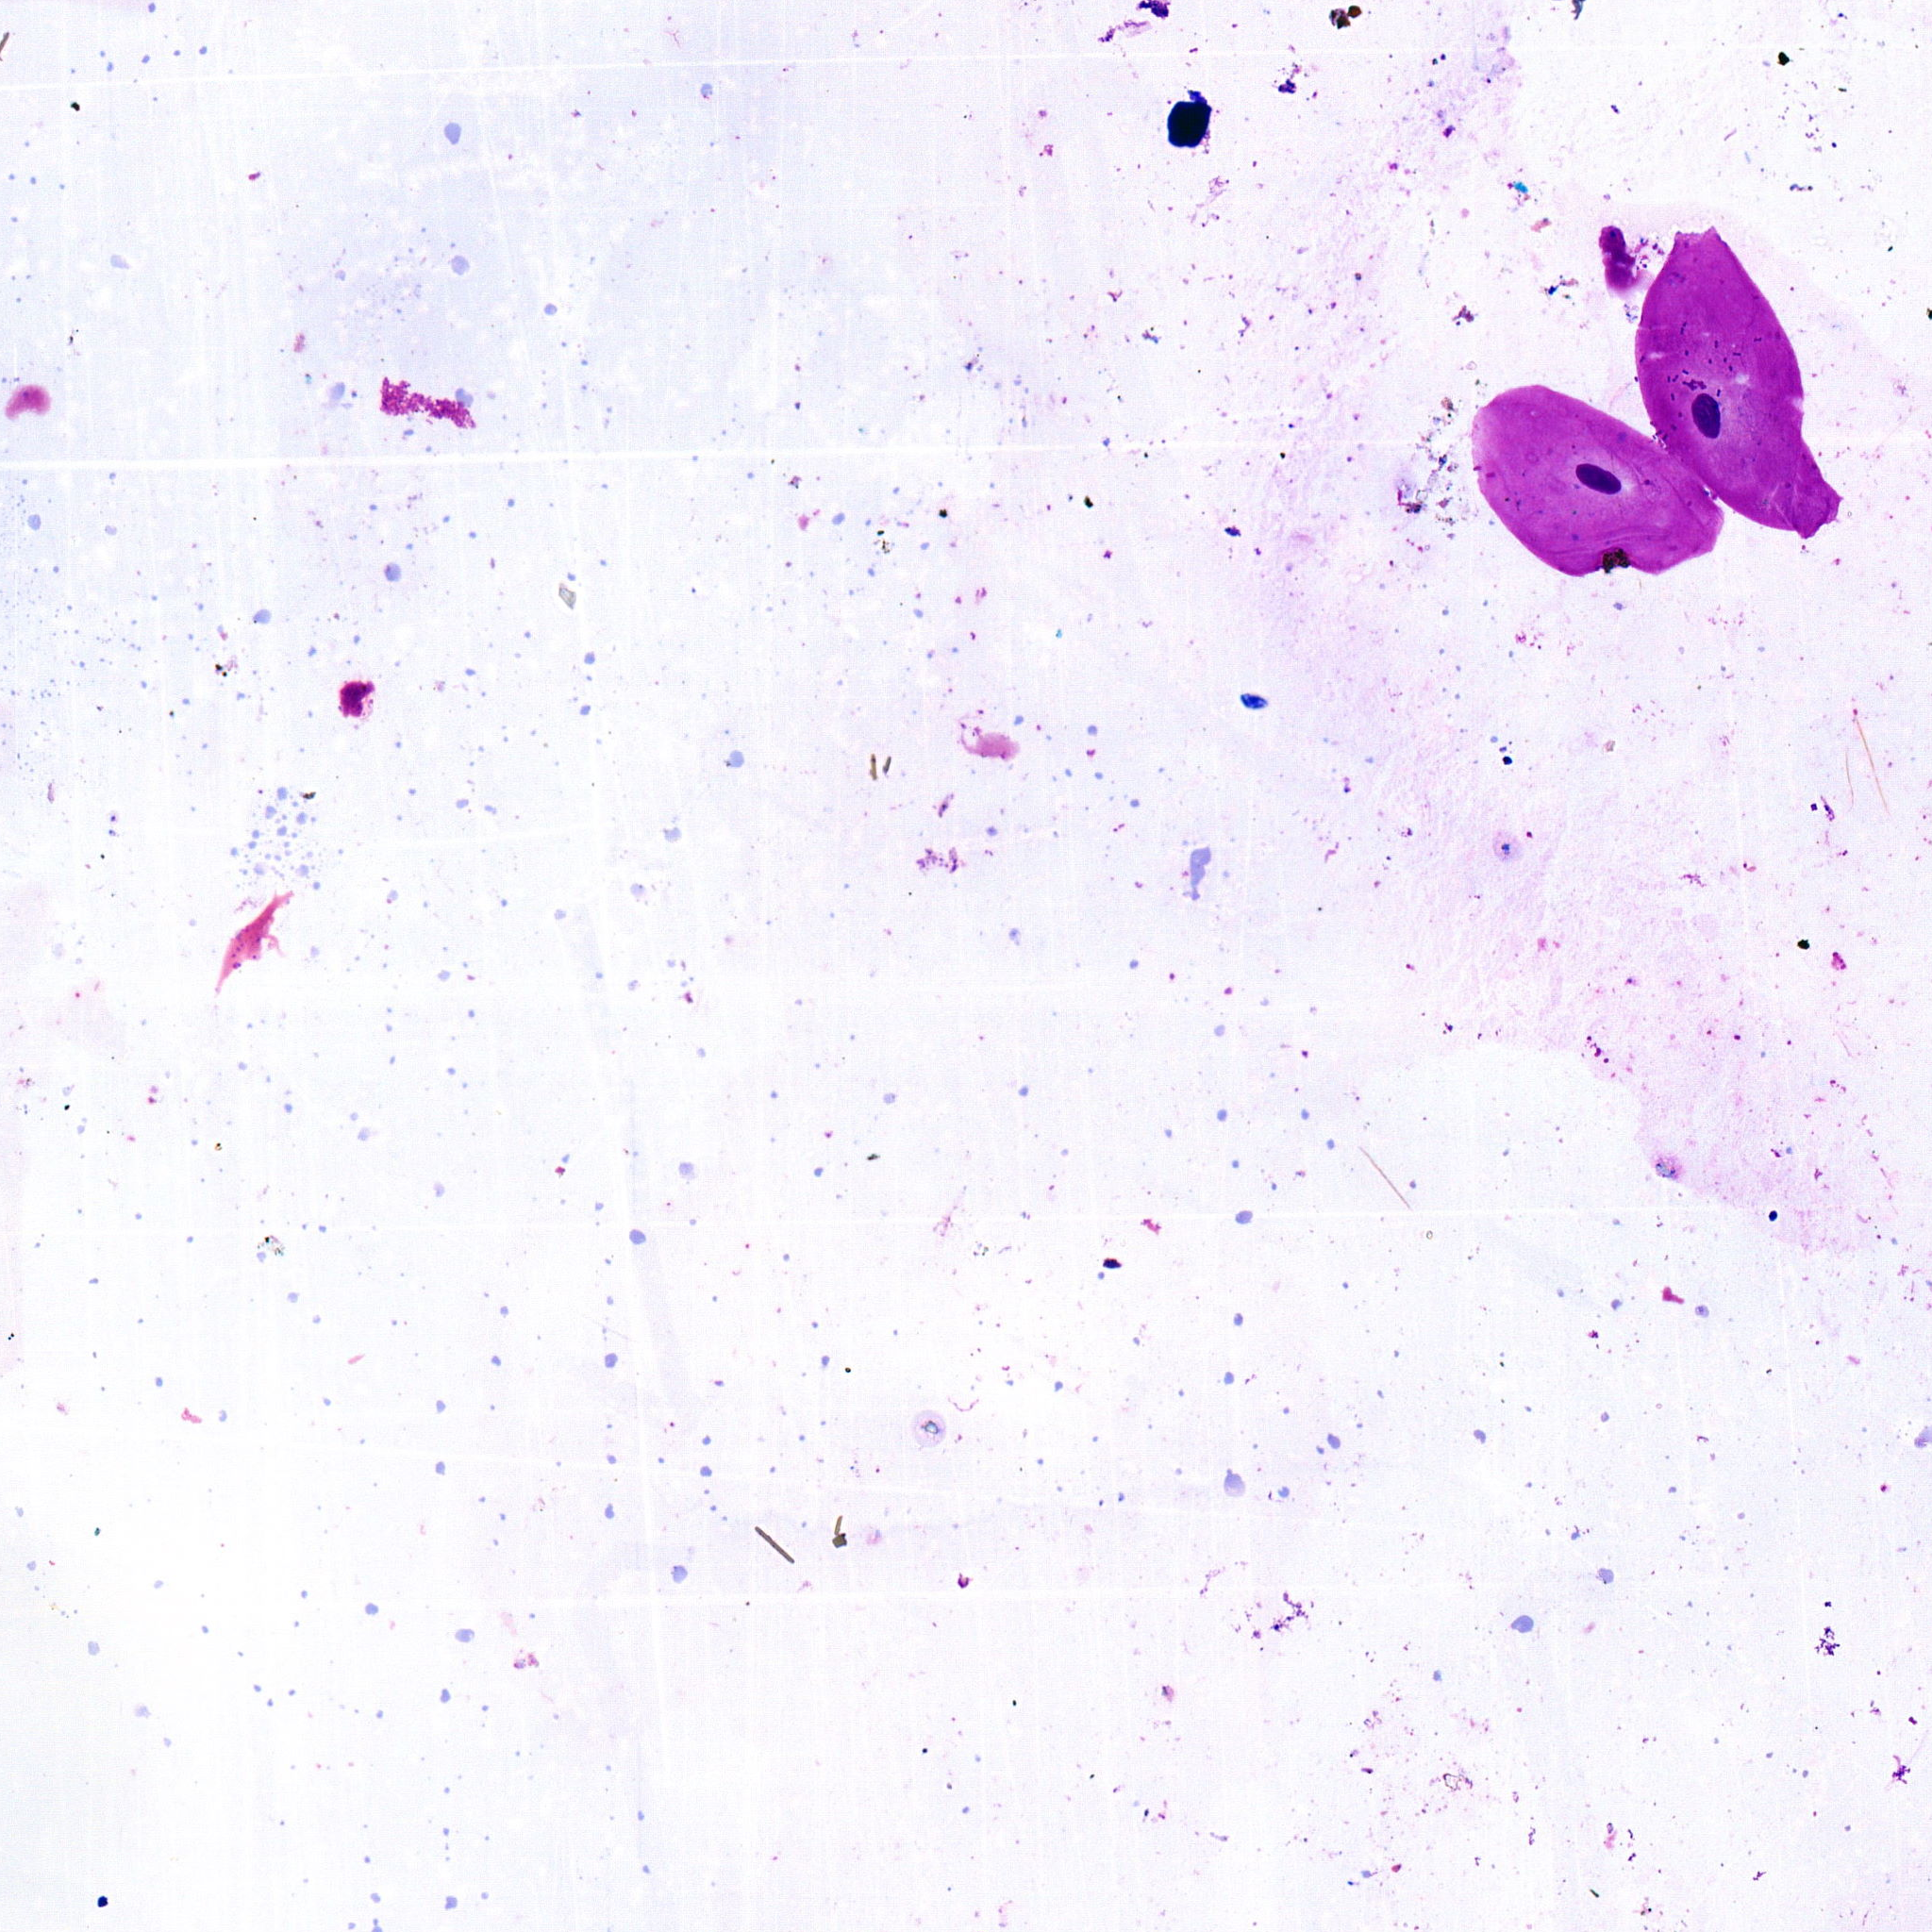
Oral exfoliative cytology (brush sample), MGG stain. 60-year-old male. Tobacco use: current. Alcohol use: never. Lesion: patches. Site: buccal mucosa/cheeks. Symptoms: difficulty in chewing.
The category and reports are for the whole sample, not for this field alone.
The sample was graded category I on a scale from I to IV: benign squamous cells without atypia.
Patient's initial cytology report: Normal.
Review of this slide: NILM.
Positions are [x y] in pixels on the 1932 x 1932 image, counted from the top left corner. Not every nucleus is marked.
Nuclei: [1707 416]; [1598 479]